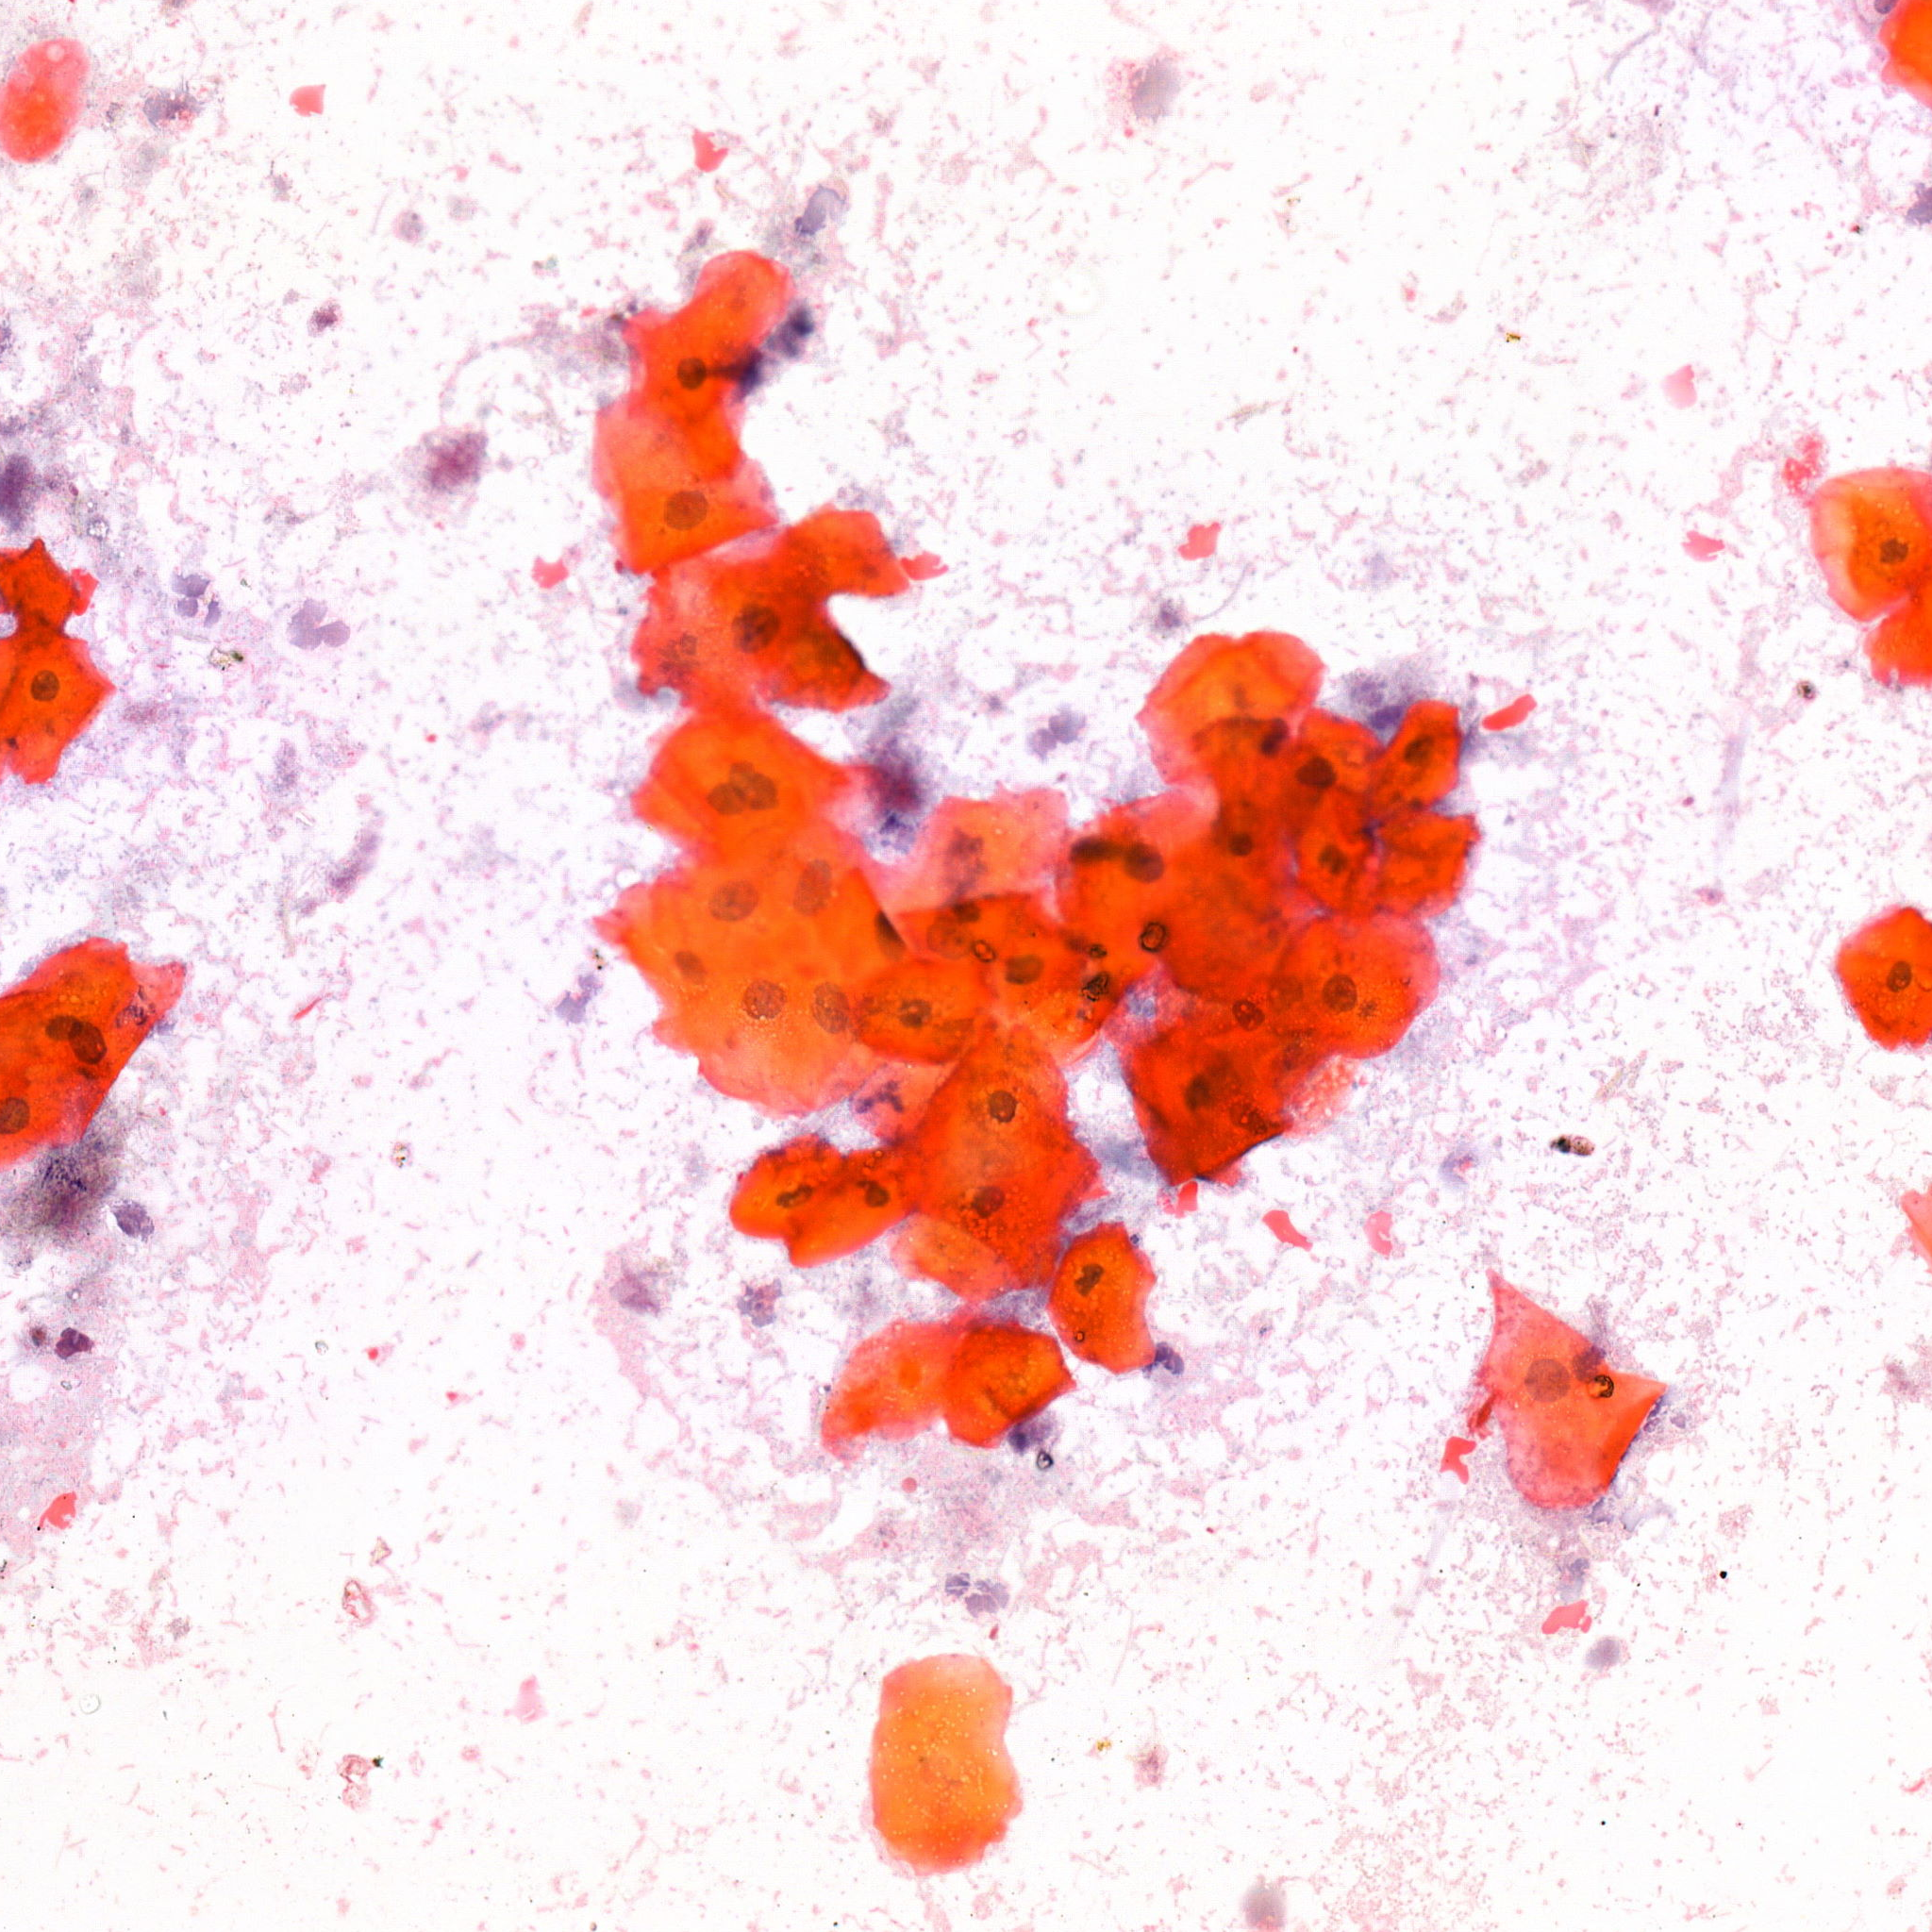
Oral brush cytology, Papanicolaou stain.
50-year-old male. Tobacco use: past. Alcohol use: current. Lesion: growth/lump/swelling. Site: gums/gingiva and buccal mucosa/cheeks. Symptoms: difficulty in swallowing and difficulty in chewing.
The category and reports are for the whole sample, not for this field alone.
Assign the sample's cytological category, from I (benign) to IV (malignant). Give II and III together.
Category I: benign squamous cells without atypia.
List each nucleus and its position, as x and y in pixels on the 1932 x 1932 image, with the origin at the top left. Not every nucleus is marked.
Nuclei: x=691, y=372; x=687, y=510; x=1896, y=553; x=756, y=630; x=46, y=685; x=1416, y=750; x=1315, y=772; x=1241, y=843; x=1146, y=862; x=813, y=887; x=733, y=900; x=949, y=943; x=691, y=966; x=1025, y=969; x=1899, y=978; x=1287, y=993; x=1340, y=993; x=763, y=998; x=831, y=1008; x=915, y=1013; x=1249, y=1015; x=61, y=1028; x=88, y=1042; x=1002, y=1106; x=15, y=1116; x=876, y=1194; x=989, y=1201; x=1089, y=1280; x=1548, y=1380
Original report on the patient: Focal dense lymphocytic infiltrate with fibrosis.
Later read of this slide: Normal, uneven smear.